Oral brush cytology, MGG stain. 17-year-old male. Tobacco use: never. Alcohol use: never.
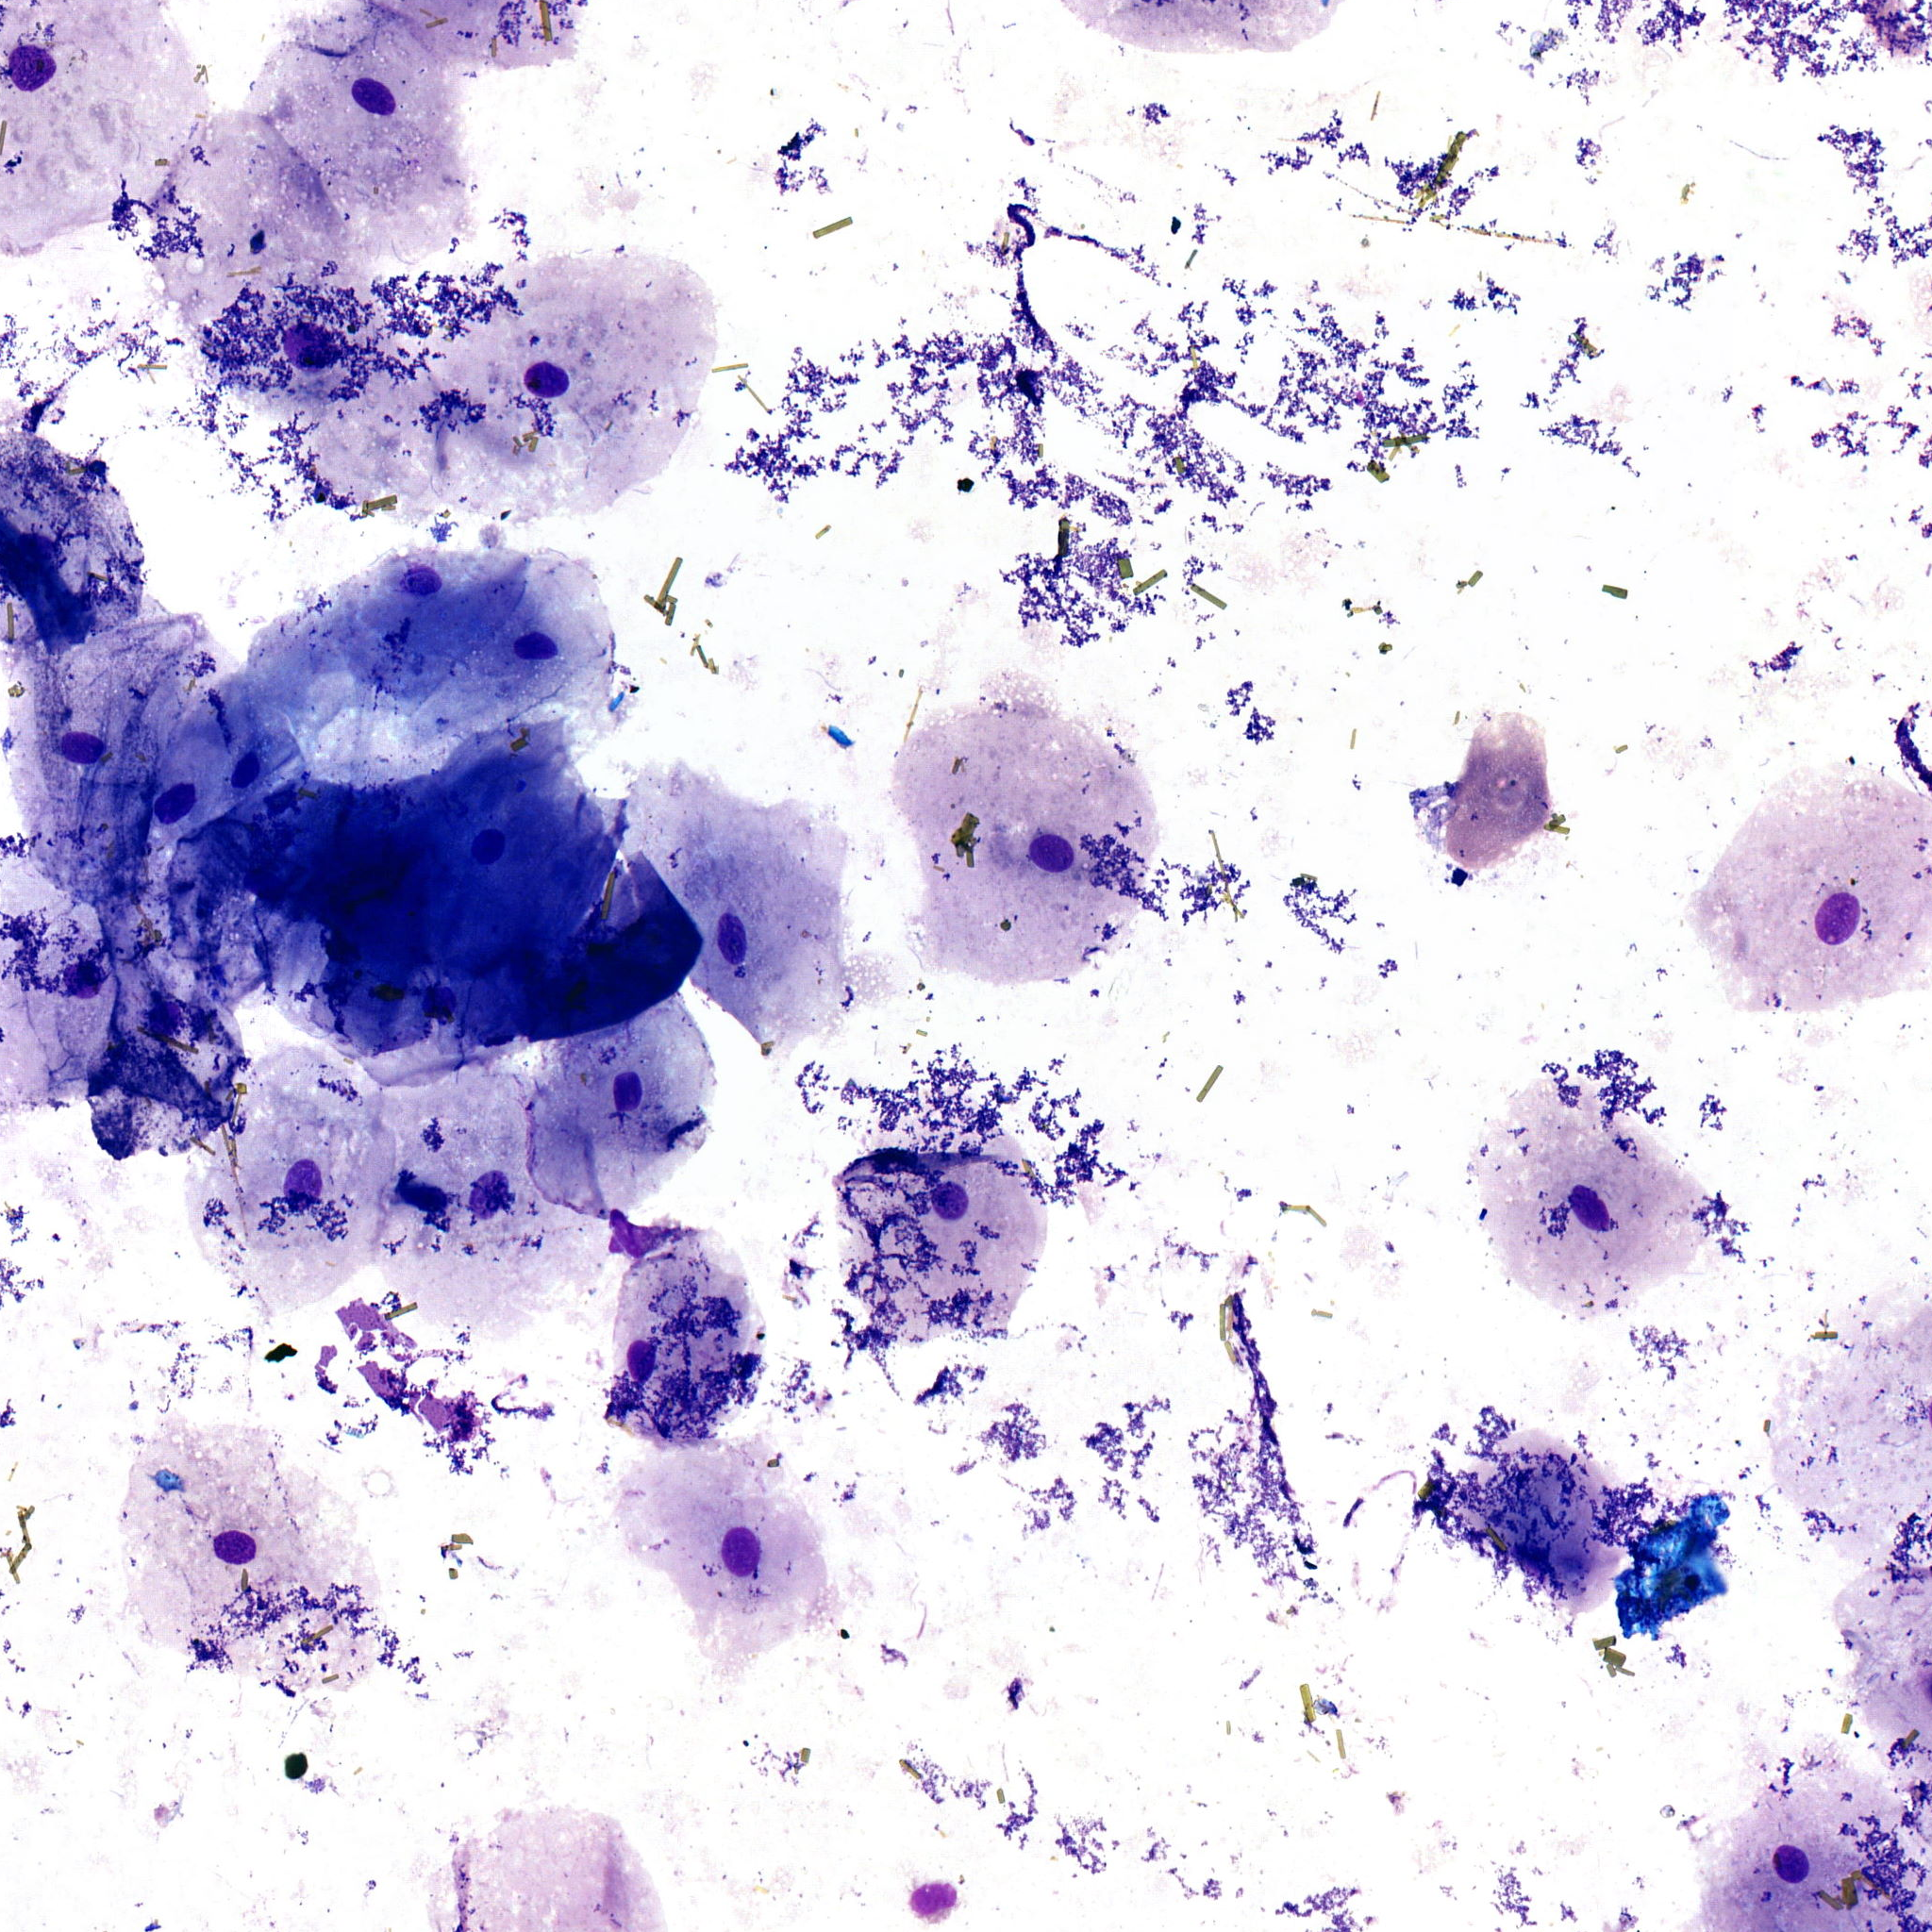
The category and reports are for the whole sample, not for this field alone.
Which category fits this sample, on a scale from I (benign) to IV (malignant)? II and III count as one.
Category I: benign squamous cells without atypia.
First report, for the patient: Normal.
Second report, for this slide: NILM.
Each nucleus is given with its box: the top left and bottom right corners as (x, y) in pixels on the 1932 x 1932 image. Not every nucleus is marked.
Nuclei: (9, 46), (58, 93); (349, 77), (397, 116); (281, 323), (341, 371); (521, 361), (570, 399); (405, 567), (441, 594); (514, 632), (558, 659); (61, 731), (105, 763); (156, 784), (195, 823); (474, 830), (505, 864); (1028, 834), (1074, 874); (1816, 893), (1859, 944); (718, 912), (747, 963); (61, 960), (104, 999); (613, 1070), (641, 1113); (285, 1159), (322, 1212); (470, 1171), (508, 1220); (931, 1182), (968, 1221); (1568, 1185), (1608, 1231); (627, 1340), (656, 1383); (211, 1530), (256, 1563); (721, 1526), (761, 1575); (1774, 1844), (1807, 1885)